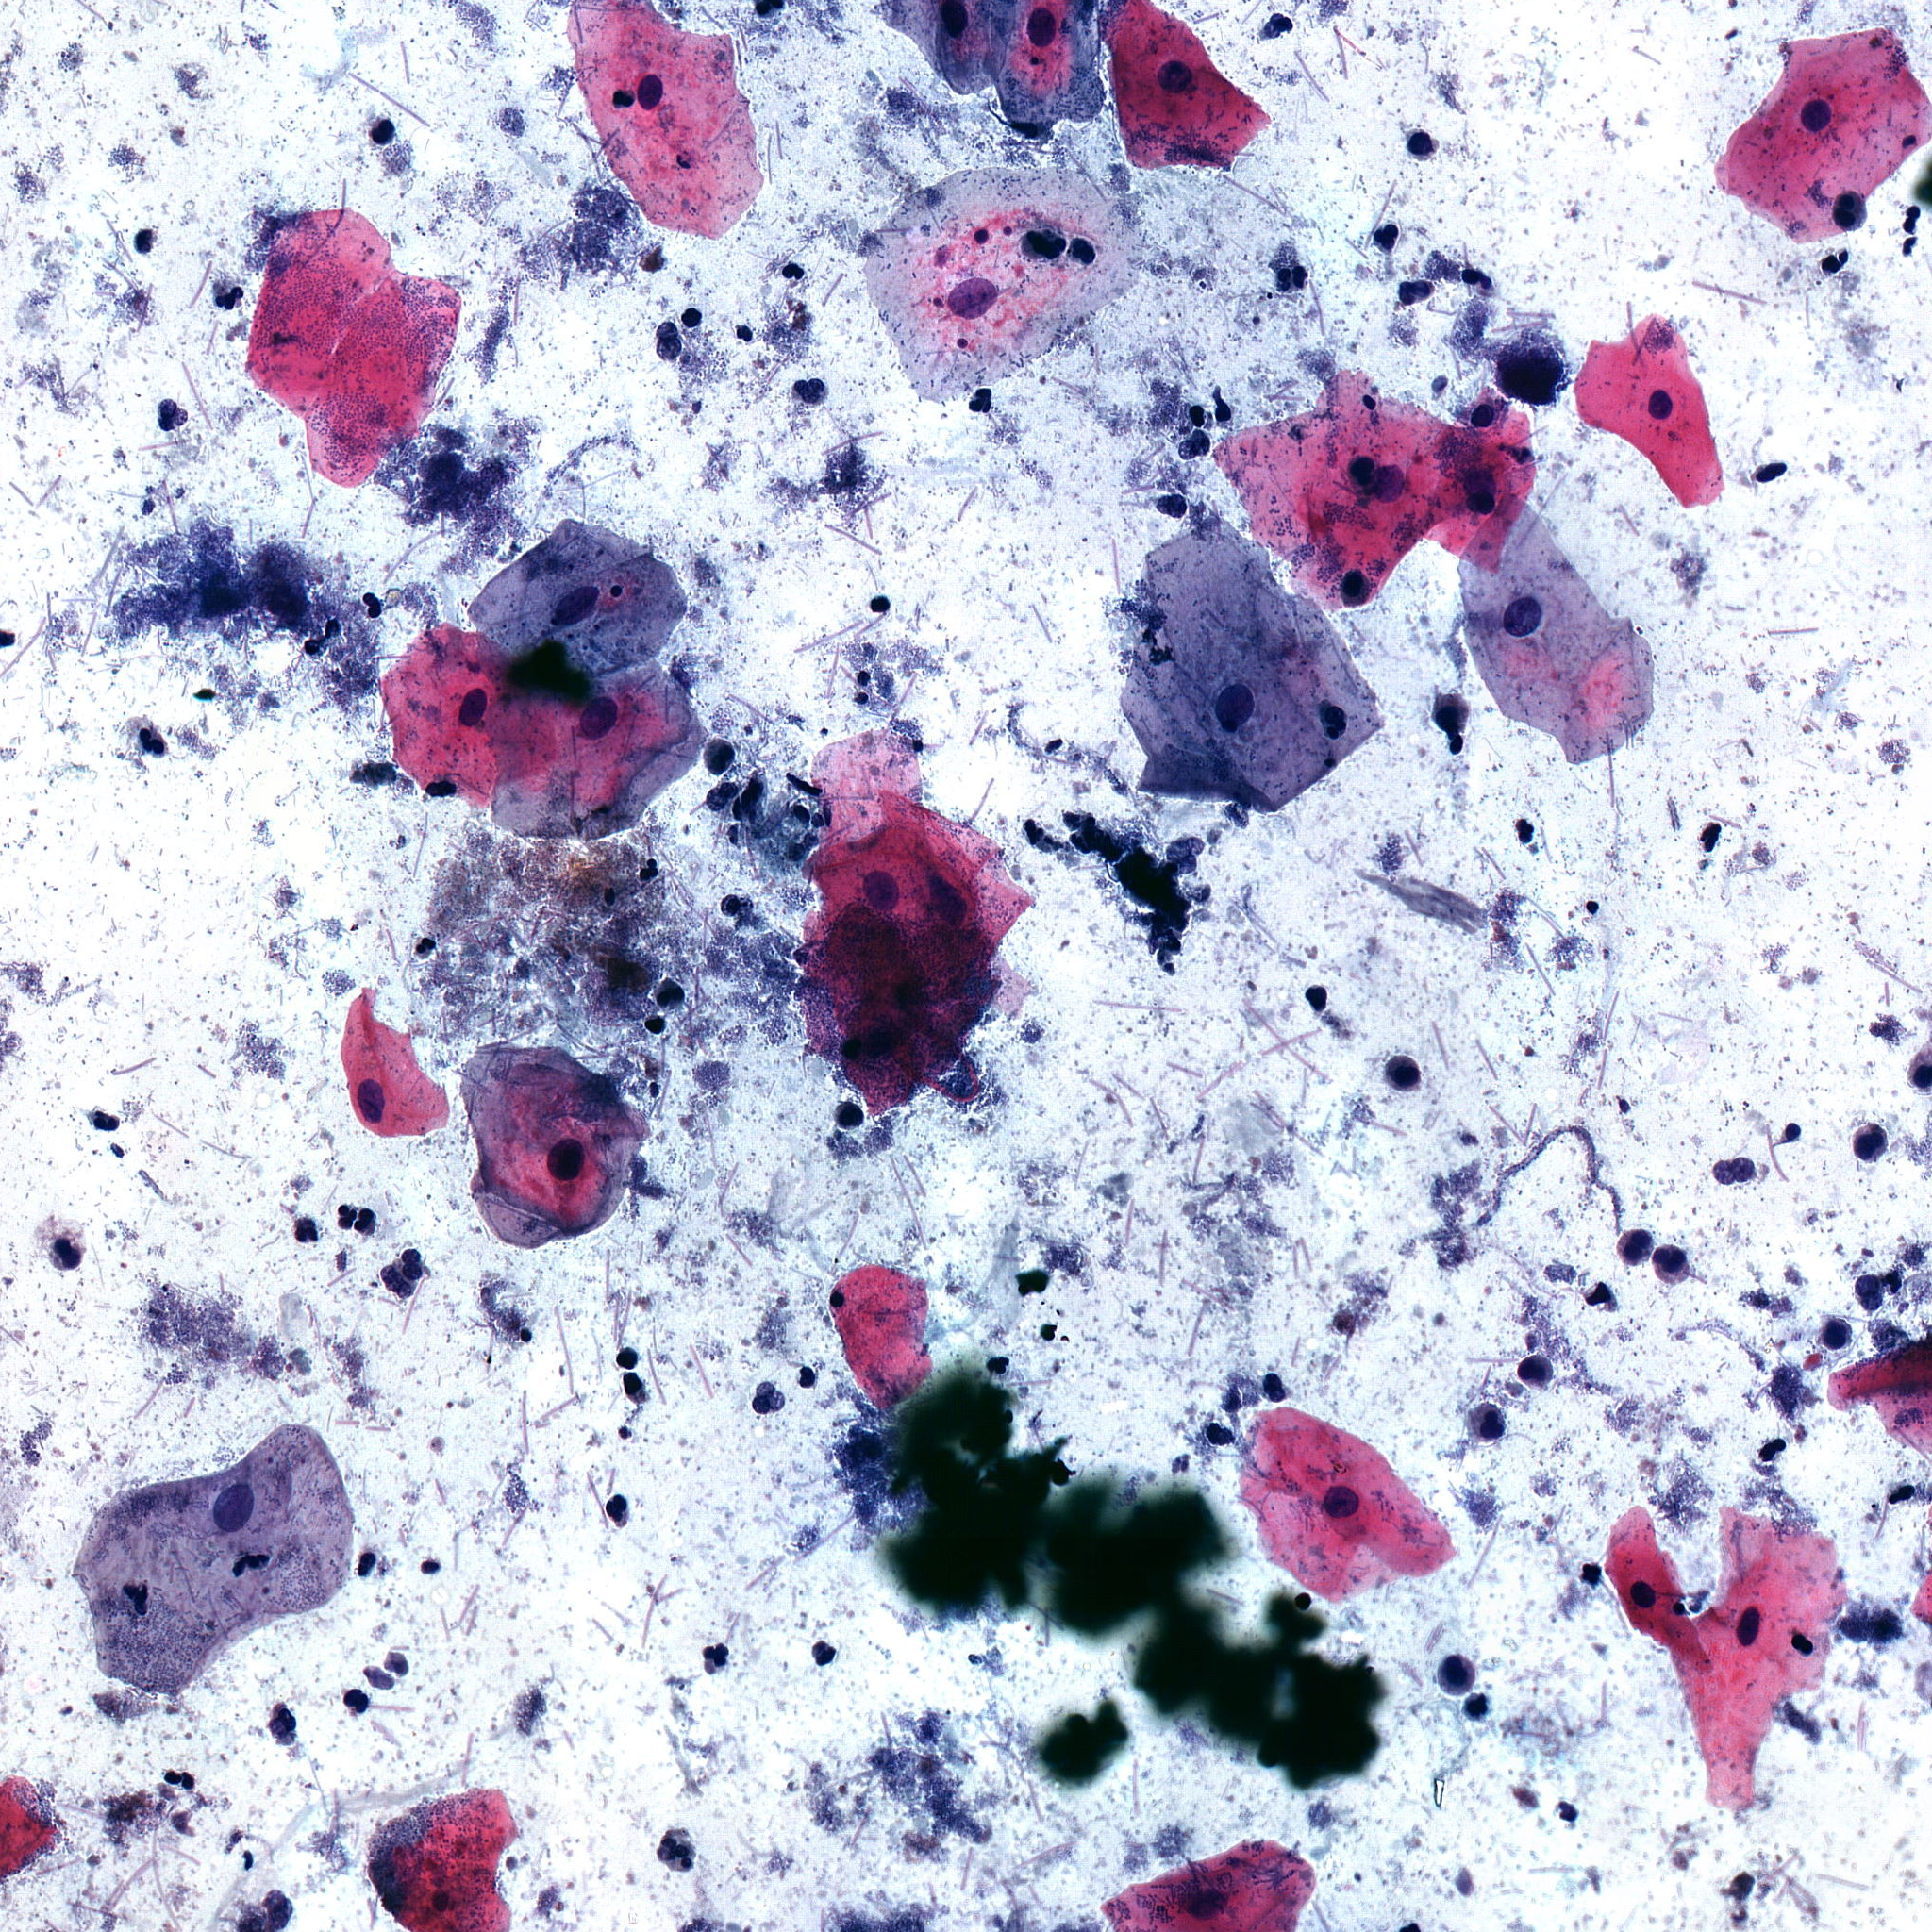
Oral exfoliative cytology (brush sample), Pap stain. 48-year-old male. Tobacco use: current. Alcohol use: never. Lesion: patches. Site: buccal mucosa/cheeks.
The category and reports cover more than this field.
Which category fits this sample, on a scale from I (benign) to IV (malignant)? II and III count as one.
Category I: benign squamous cells without atypia.
Original report on the patient: Normal.
Later read of this slide: NILM.
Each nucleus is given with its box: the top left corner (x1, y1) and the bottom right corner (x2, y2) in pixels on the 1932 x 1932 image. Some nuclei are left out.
Nuclei: x1=942, y1=0, x2=966, y2=35; x1=1027, y1=8, x2=1055, y2=46; x1=1159, y1=60, x2=1192, y2=92; x1=637, y1=75, x2=663, y2=110; x1=1800, y1=99, x2=1830, y2=131; x1=949, y1=278, x2=995, y2=318; x1=1649, y1=390, x2=1673, y2=419; x1=1465, y1=470, x2=1495, y2=496; x1=1373, y1=465, x2=1403, y2=504; x1=554, y1=587, x2=598, y2=622; x1=1505, y1=598, x2=1541, y2=636; x1=460, y1=690, x2=488, y2=726; x1=1216, y1=685, x2=1254, y2=731; x1=580, y1=699, x2=617, y2=740; x1=865, y1=872, x2=899, y2=910; x1=930, y1=877, x2=964, y2=926; x1=357, y1=1078, x2=385, y2=1124; x1=547, y1=1141, x2=583, y2=1181; x1=1325, y1=1486, x2=1360, y2=1518; x1=215, y1=1484, x2=254, y2=1532; x1=1631, y1=1581, x2=1656, y2=1607; x1=1736, y1=1607, x2=1758, y2=1646; x1=431, y1=1889, x2=448, y2=1913; x1=1186, y1=1890, x2=1227, y2=1922